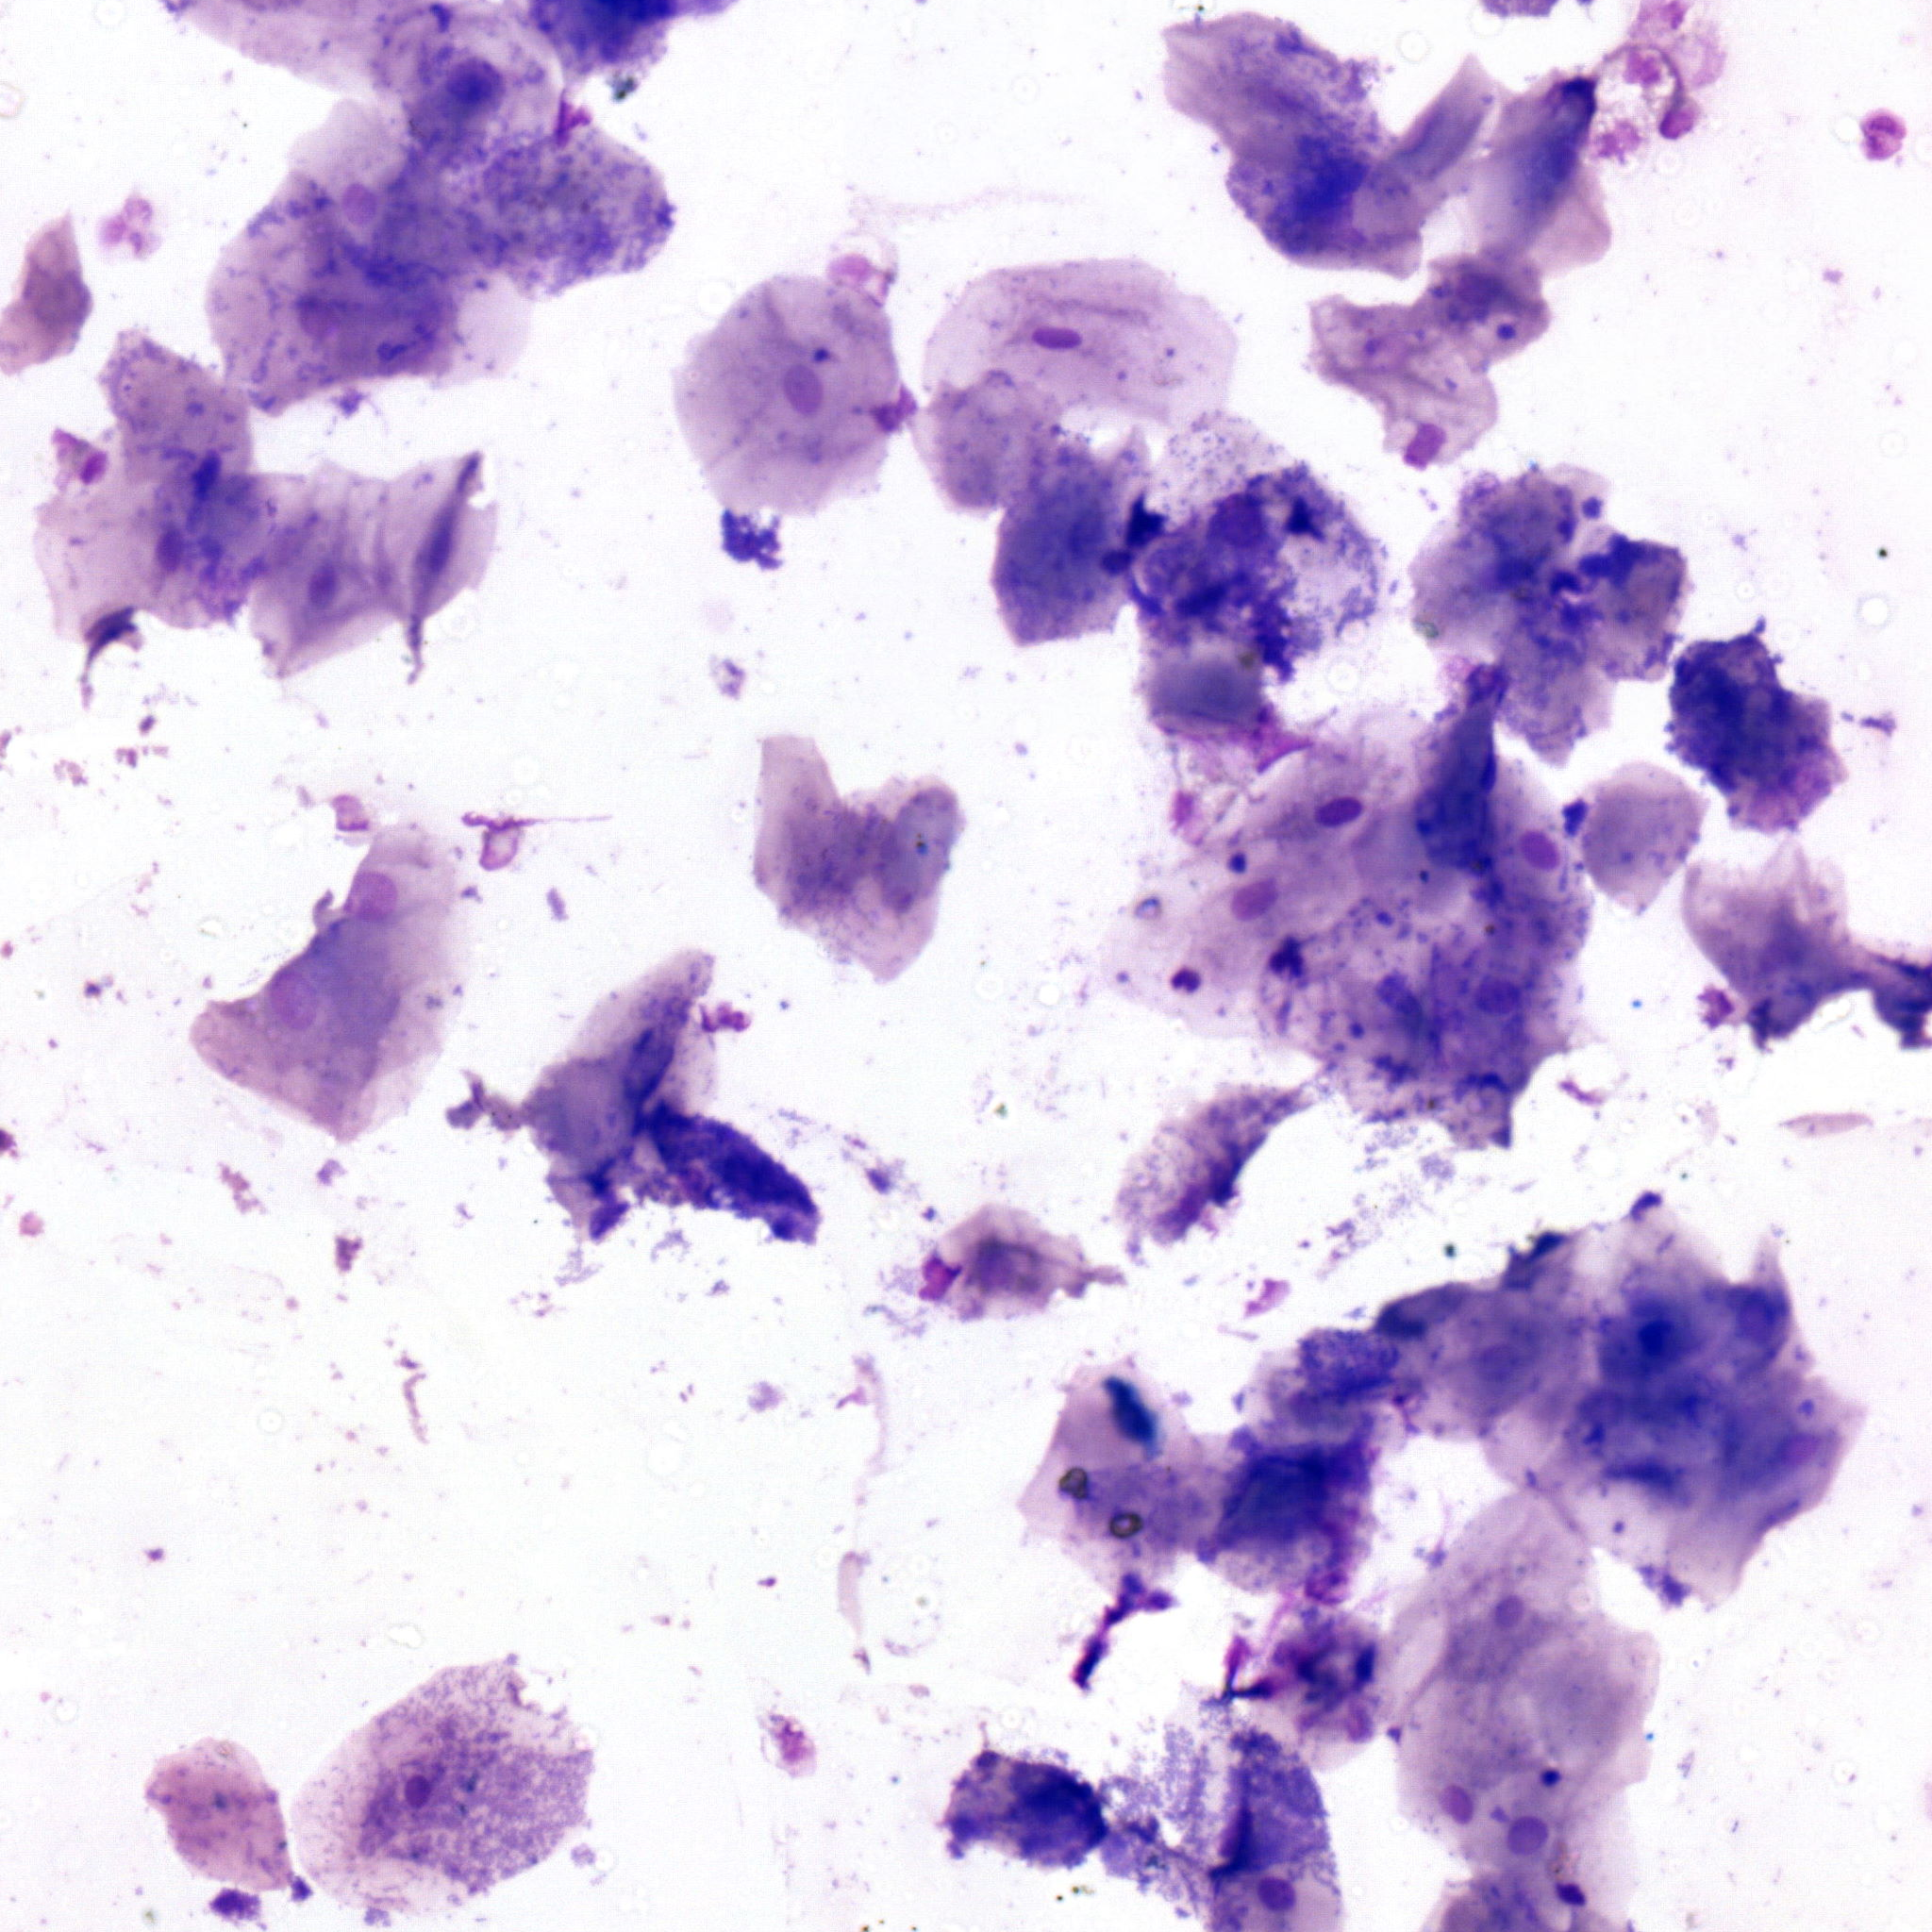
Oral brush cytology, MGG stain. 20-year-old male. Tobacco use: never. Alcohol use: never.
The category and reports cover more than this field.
The sample was graded category I on a scale from I to IV: normal or benign squamous epithelial cells, no cytological atypia.
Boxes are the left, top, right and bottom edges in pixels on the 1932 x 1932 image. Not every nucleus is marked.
Nuclei: left=449, top=55, right=502, bottom=104; left=341, top=184, right=376, bottom=227; left=1033, top=327, right=1081, bottom=348; left=783, top=364, right=822, bottom=416; left=79, top=450, right=108, bottom=483; left=159, top=528, right=183, bottom=574; left=308, top=559, right=338, bottom=605; left=1319, top=798, right=1362, bottom=824; left=1518, top=830, right=1558, bottom=870; left=344, top=872, right=396, bottom=918; left=1233, top=879, right=1277, bottom=921; left=1477, top=977, right=1517, bottom=1014; left=271, top=969, right=317, bottom=1027; left=1497, top=1595, right=1524, bottom=1624; left=405, top=1776, right=427, bottom=1804; left=1439, top=1786, right=1474, bottom=1824; left=1507, top=1817, right=1546, bottom=1853; left=1257, top=1877, right=1297, bottom=1914
Original report on the patient: Normal.
Later read of this slide: Inflammation.